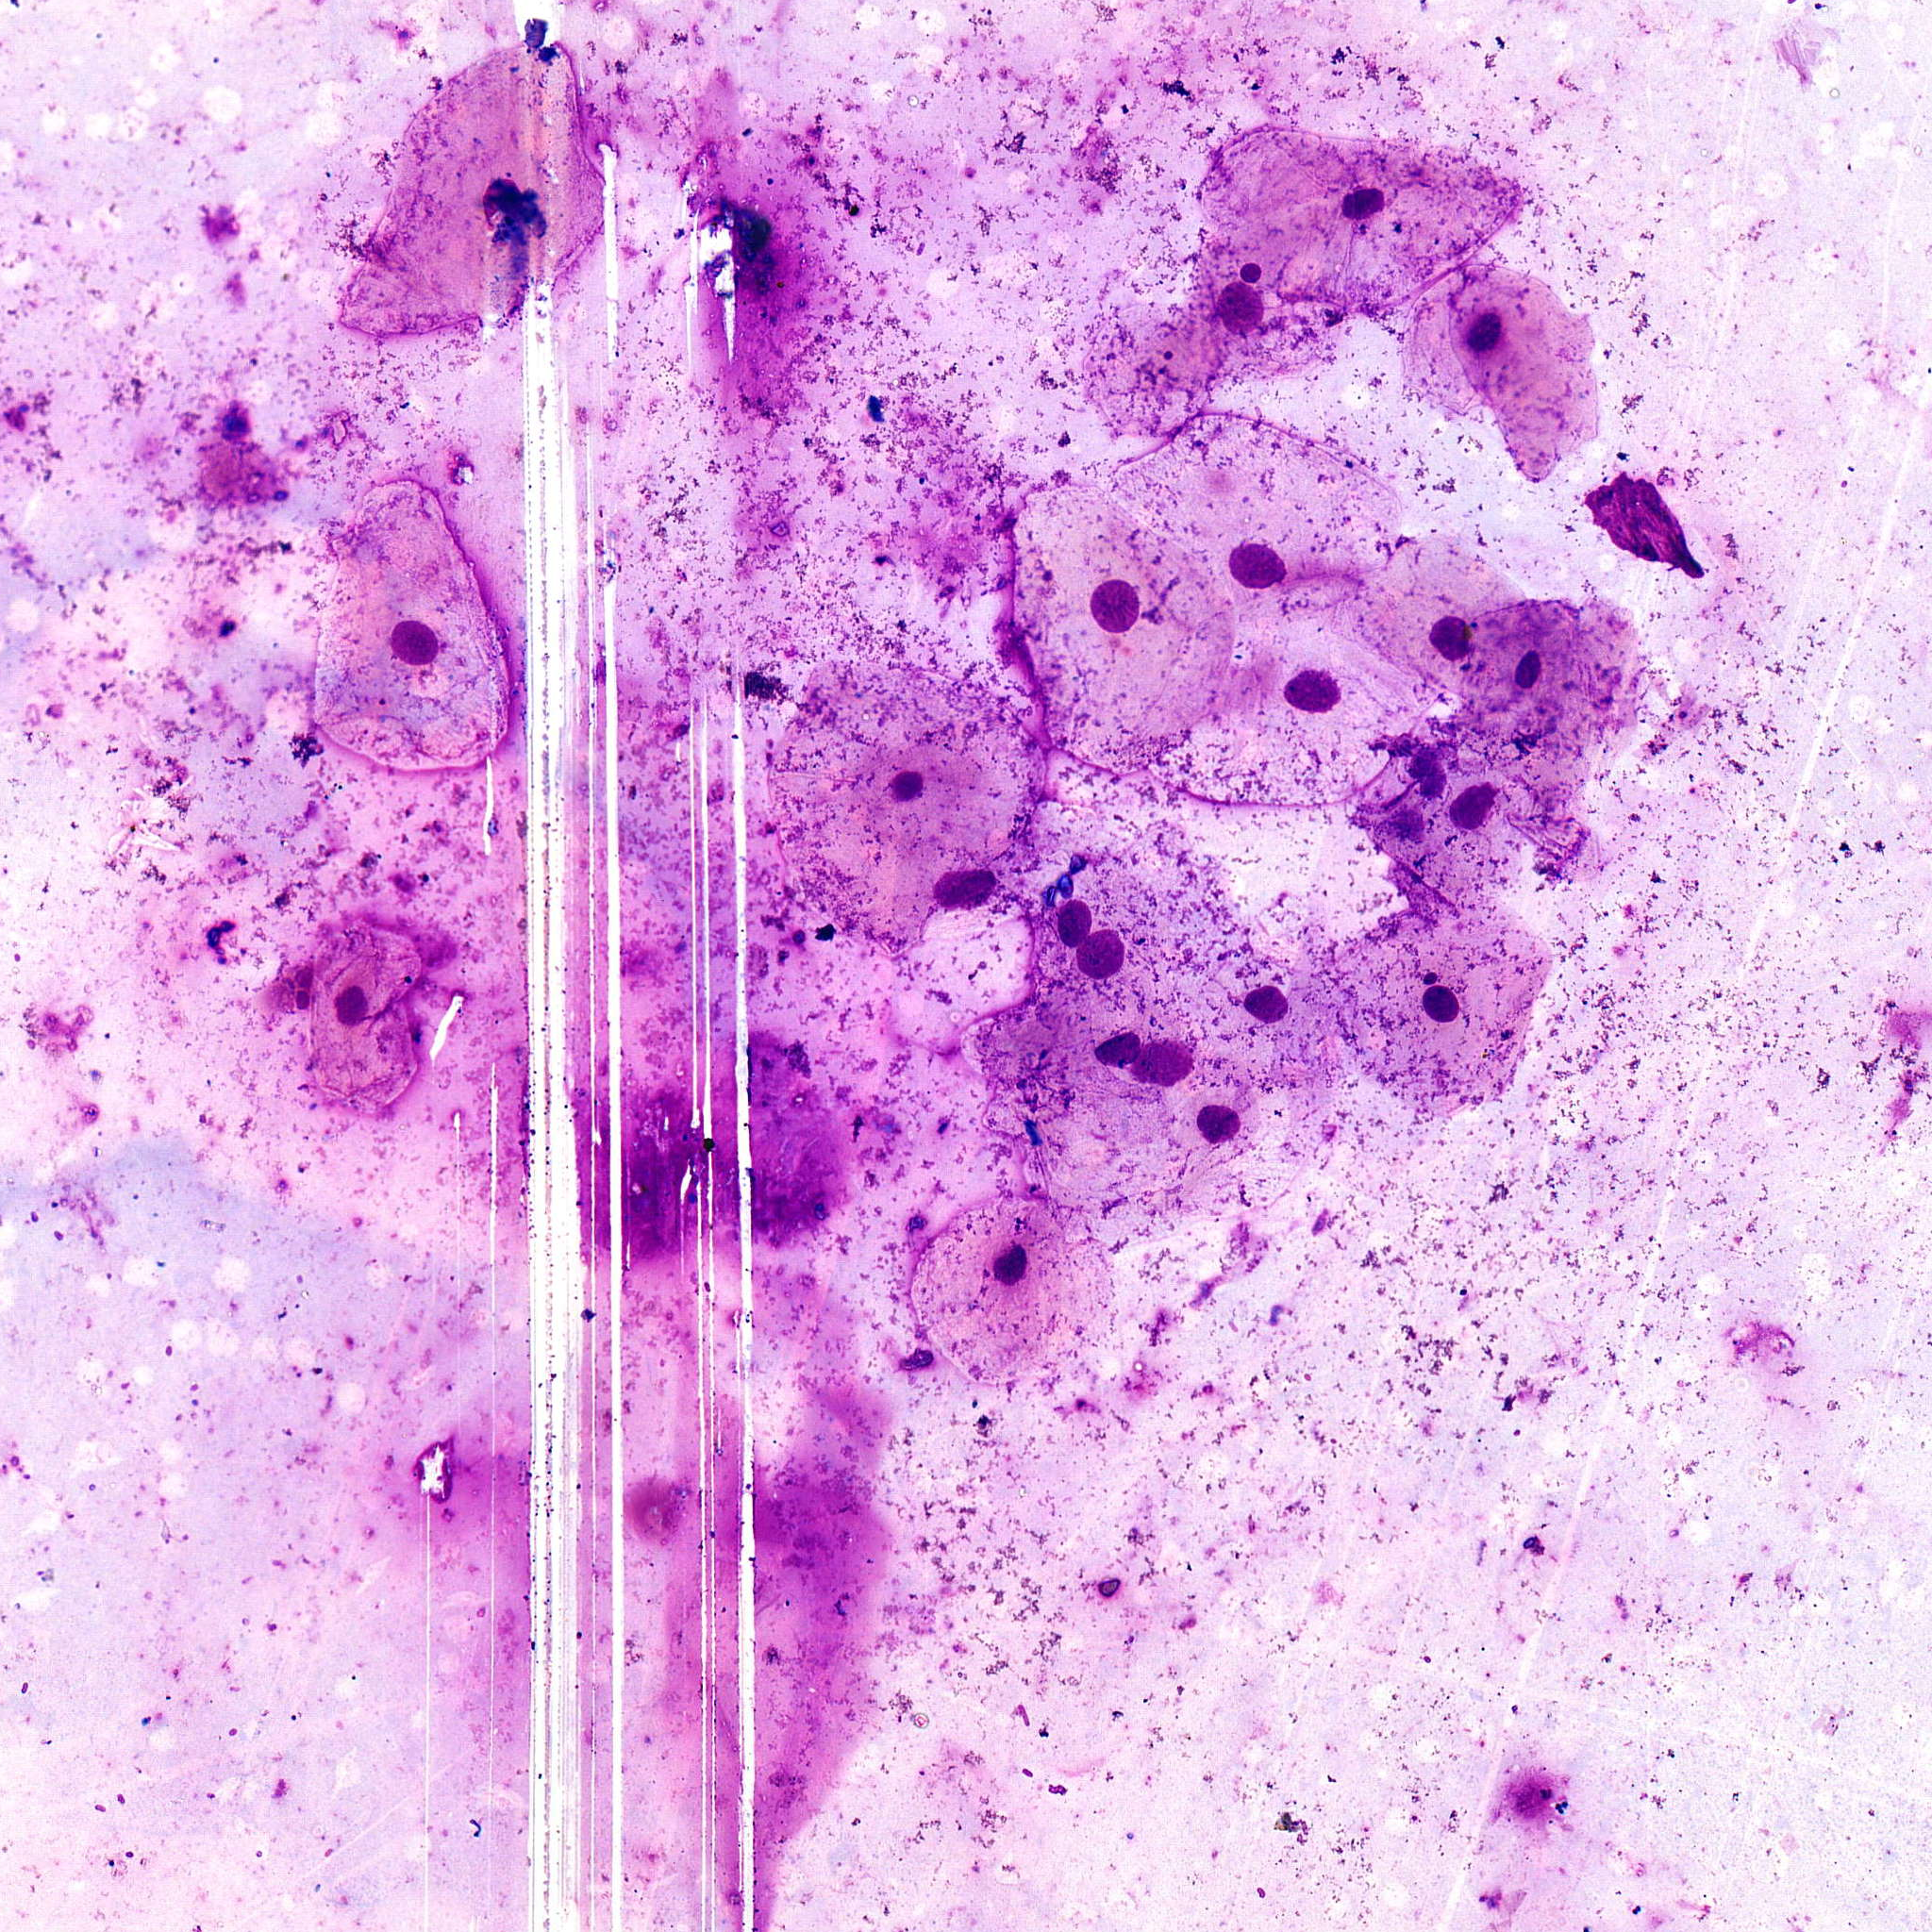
Brush smear from the mouth, MGG stain.
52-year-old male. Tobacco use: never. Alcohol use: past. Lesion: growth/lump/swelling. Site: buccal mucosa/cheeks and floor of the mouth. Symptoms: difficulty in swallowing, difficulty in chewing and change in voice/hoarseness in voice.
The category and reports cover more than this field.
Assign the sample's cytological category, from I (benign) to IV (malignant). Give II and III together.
Category I: benign squamous cells without atypia.
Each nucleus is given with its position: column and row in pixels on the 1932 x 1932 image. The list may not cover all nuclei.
Nuclei: column 1363, row 204; column 1241, row 308; column 1484, row 332; column 1257, row 566; column 1115, row 606; column 1451, row 638; column 415, row 643; column 1528, row 670; column 1311, row 691; column 906, row 786; column 1472, row 807; column 965, row 891; column 1075, row 923; column 1101, row 955; column 1266, row 1003; column 1440, row 1003; column 351, row 1005; column 1163, row 1063; column 1217, row 1124; column 1009, row 1264
Original report on the patient: Normal.
Later read of this slide: NILM.